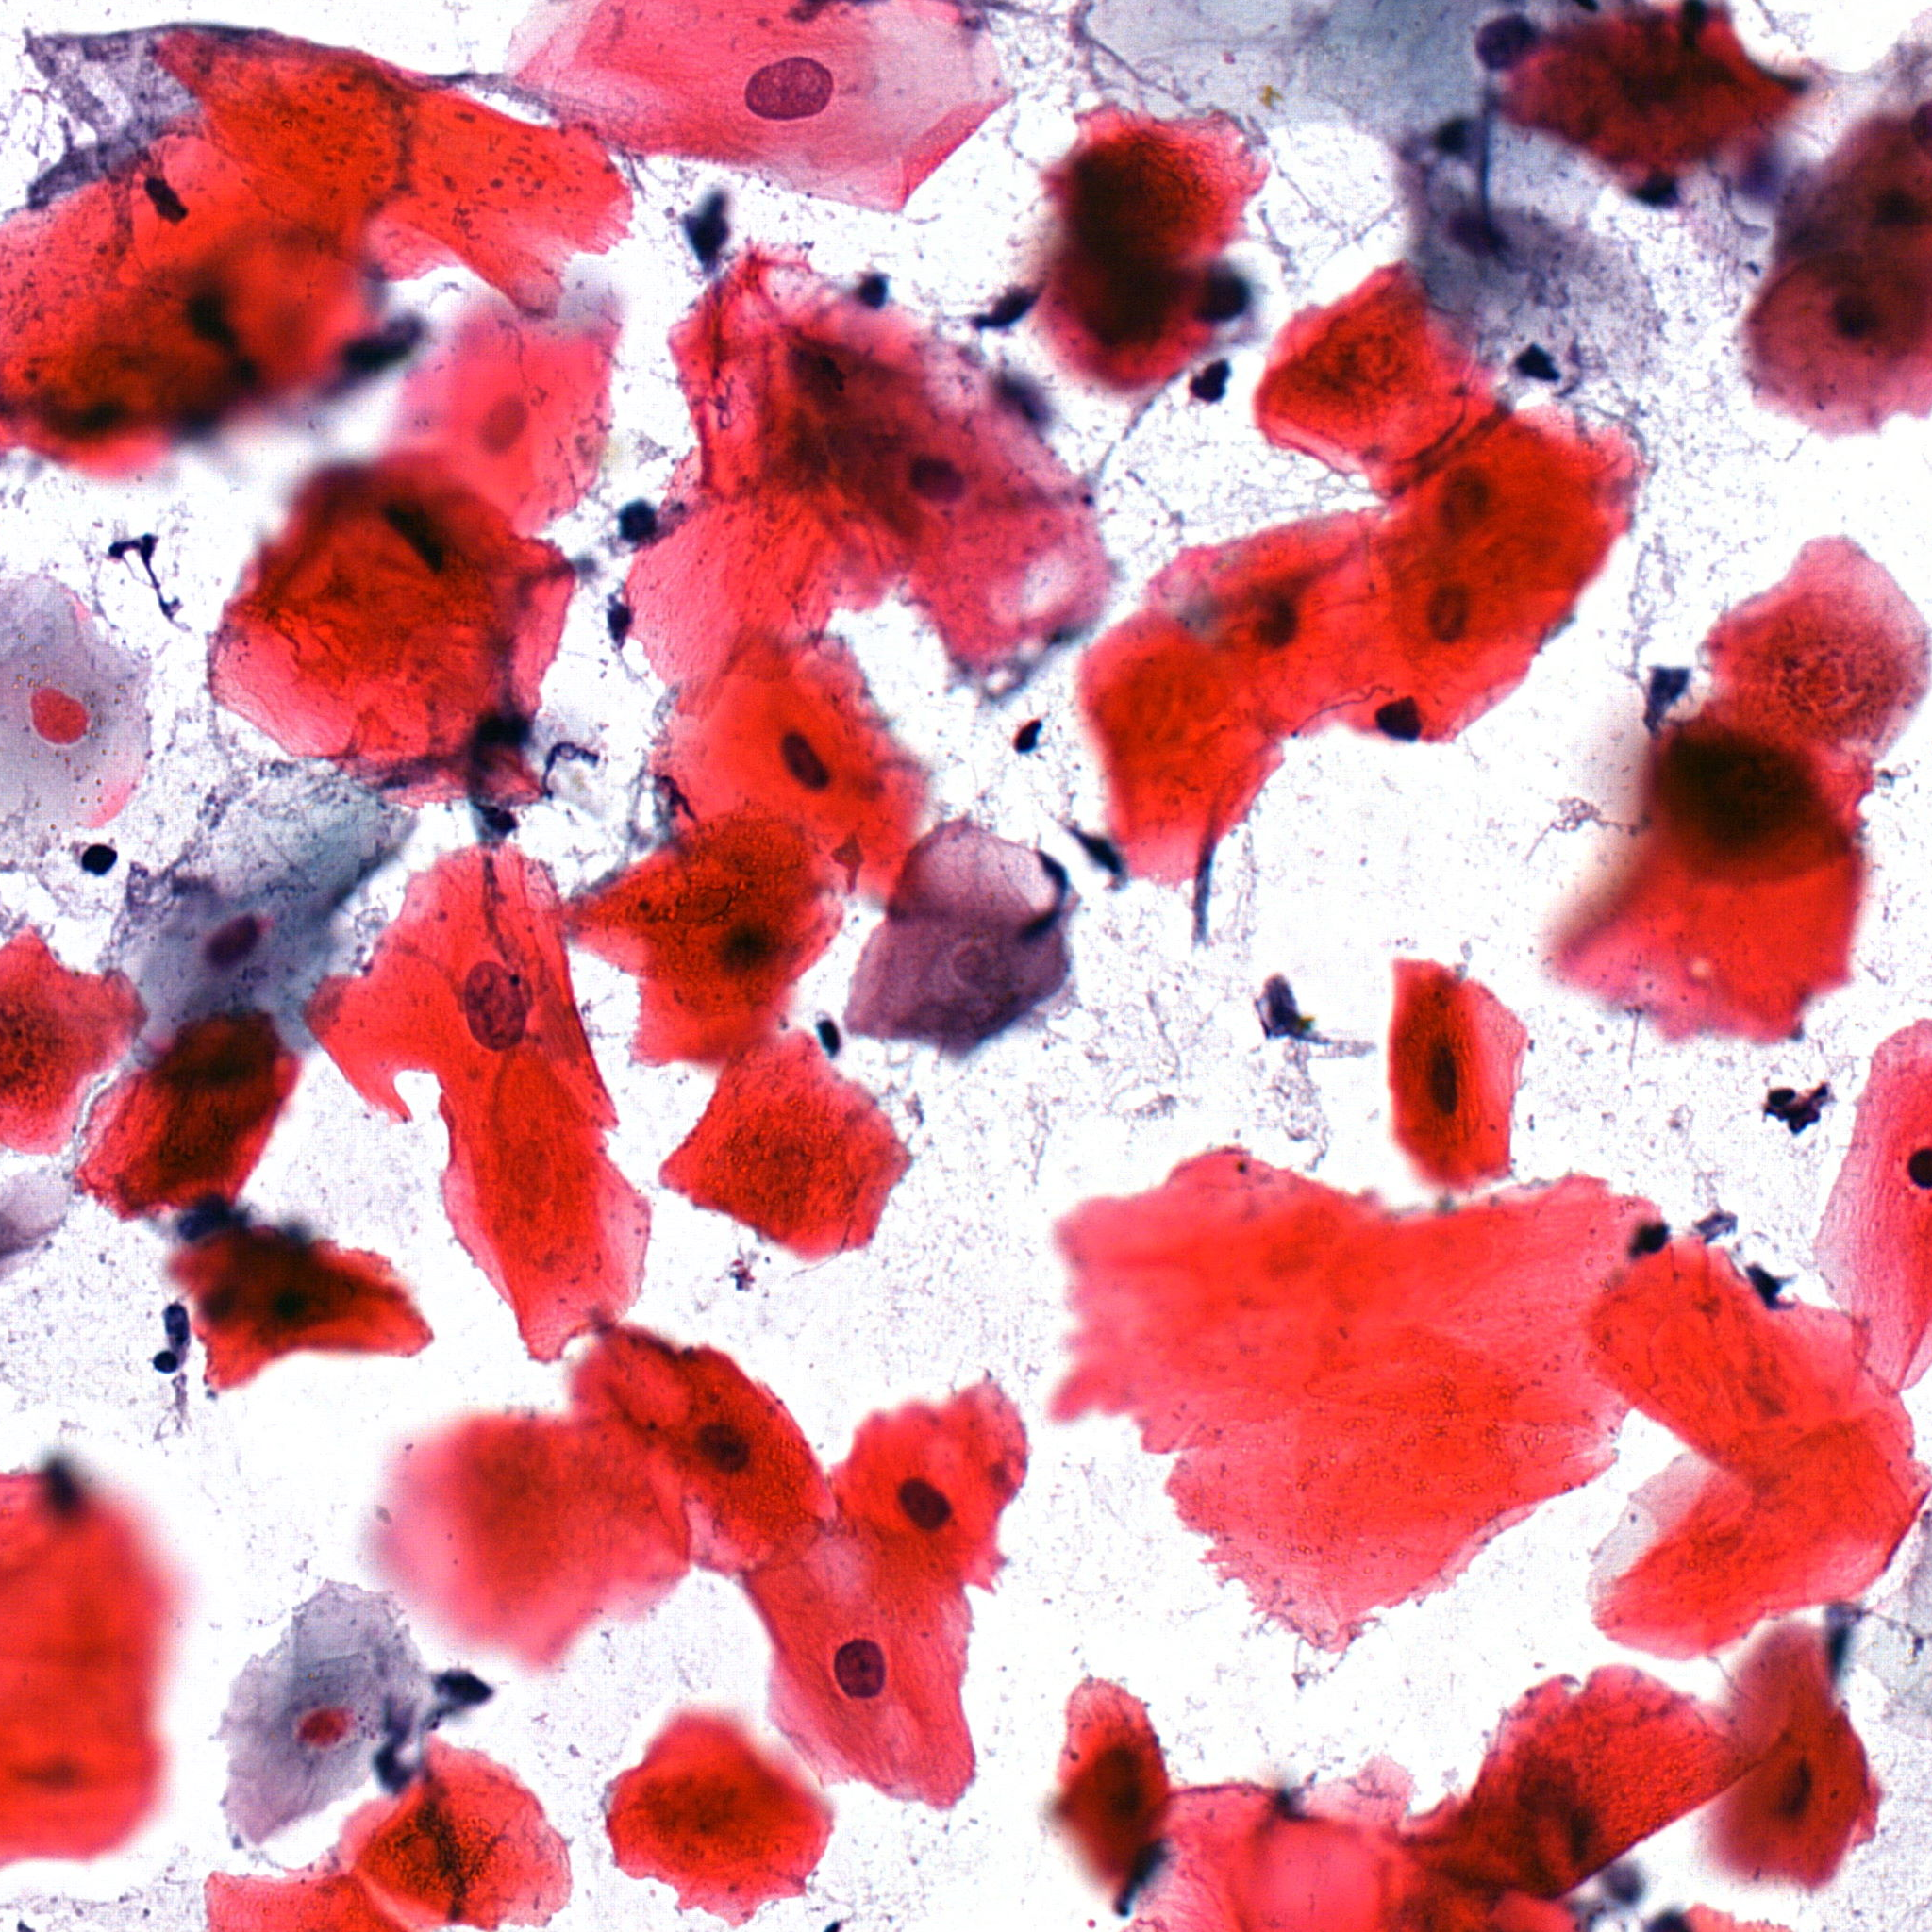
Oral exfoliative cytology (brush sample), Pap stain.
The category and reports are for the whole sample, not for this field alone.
Sample category II or III (scale I to IV): mild changes up to atypical or suspicious cells, not definitely malignant.
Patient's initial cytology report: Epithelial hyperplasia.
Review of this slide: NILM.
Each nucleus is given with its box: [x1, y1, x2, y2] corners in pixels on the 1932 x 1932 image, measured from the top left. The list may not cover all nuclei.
Nuclei: [745, 57, 832, 119]; [1874, 186, 1921, 223]; [483, 399, 526, 453]; [908, 456, 965, 505]; [1442, 470, 1490, 534]; [1428, 578, 1474, 643]; [34, 690, 86, 742]; [780, 730, 830, 792]; [208, 918, 261, 966]; [717, 923, 774, 973]; [467, 962, 528, 1050]; [1430, 1040, 1459, 1113]; [1910, 1153, 1932, 1186]; [273, 1287, 308, 1324]; [697, 1424, 751, 1474]; [899, 1477, 949, 1530]; [833, 1640, 887, 1700]; [301, 1707, 354, 1741]